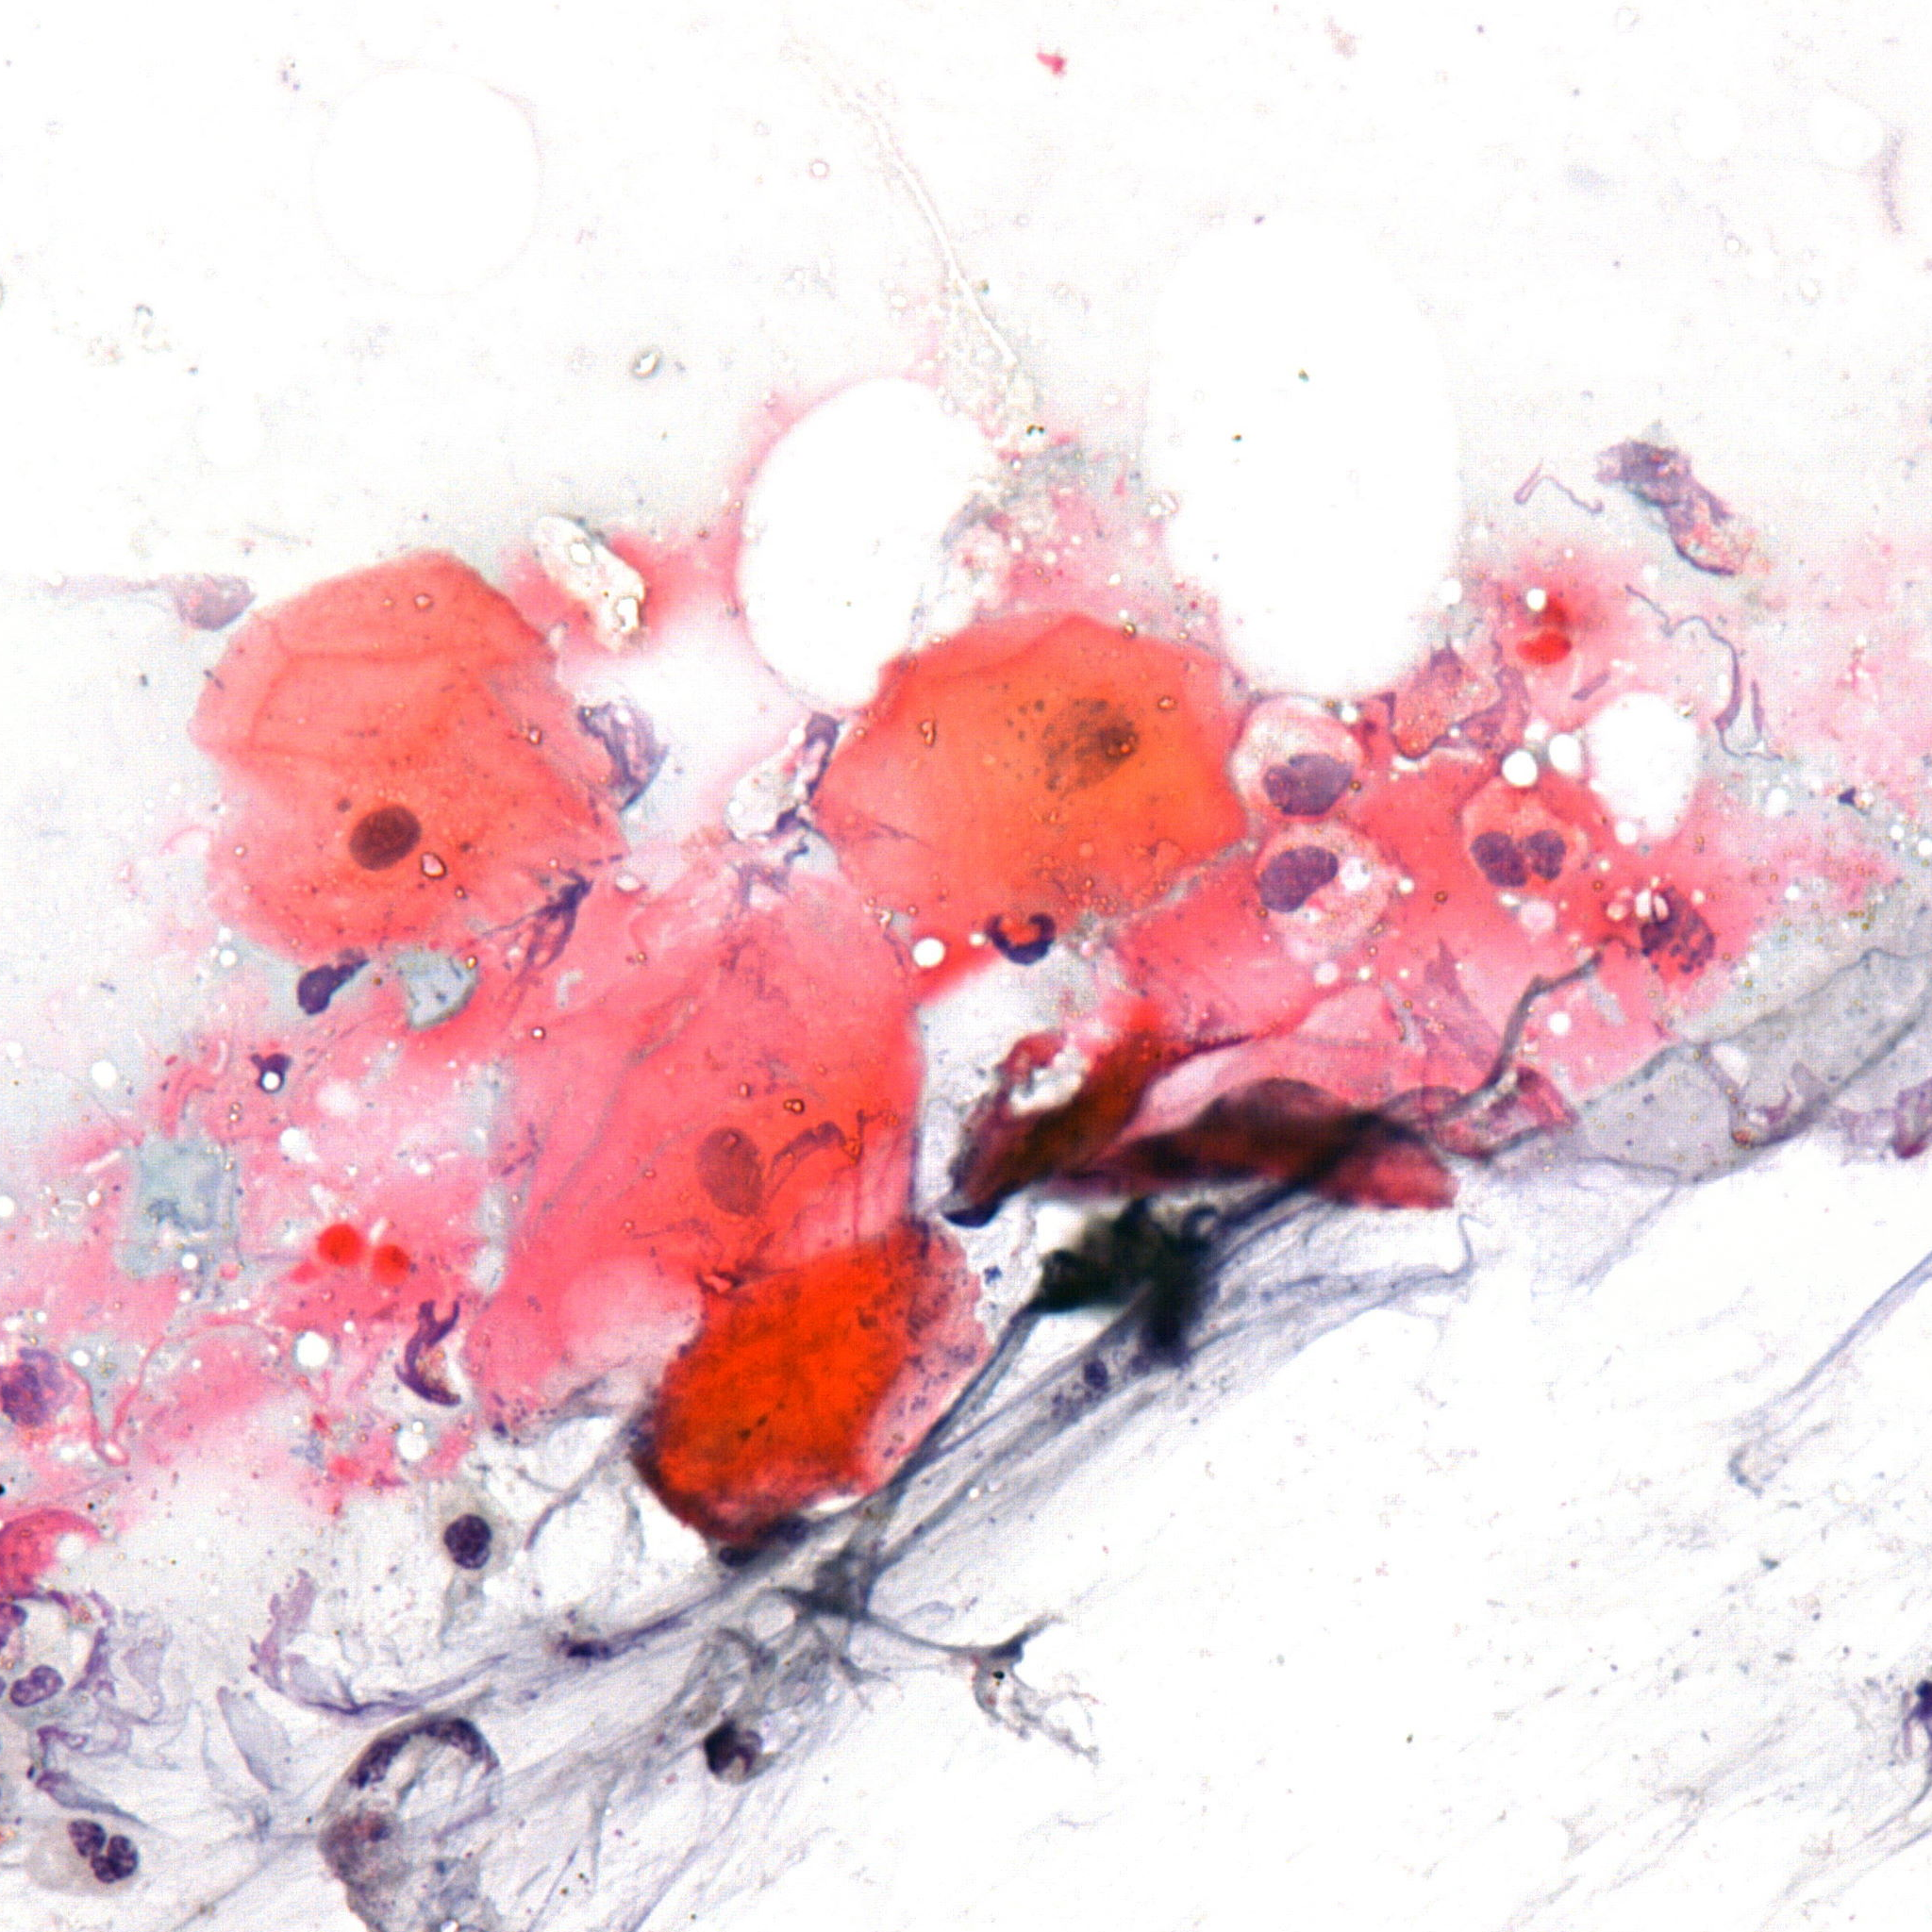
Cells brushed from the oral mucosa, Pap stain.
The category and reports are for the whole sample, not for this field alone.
The sample was graded category I on a scale from I to IV: normal or benign squamous epithelial cells, no cytological atypia.
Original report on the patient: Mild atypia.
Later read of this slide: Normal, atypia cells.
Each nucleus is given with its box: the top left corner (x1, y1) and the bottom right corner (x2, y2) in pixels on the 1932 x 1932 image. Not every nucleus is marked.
Nuclei: x1=1039, y1=702, x2=1132, y2=786; x1=348, y1=804, x2=421, y2=870; x1=1472, y1=834, x2=1524, y2=887; x1=1261, y1=848, x2=1335, y2=910; x1=697, y1=1127, x2=763, y2=1216